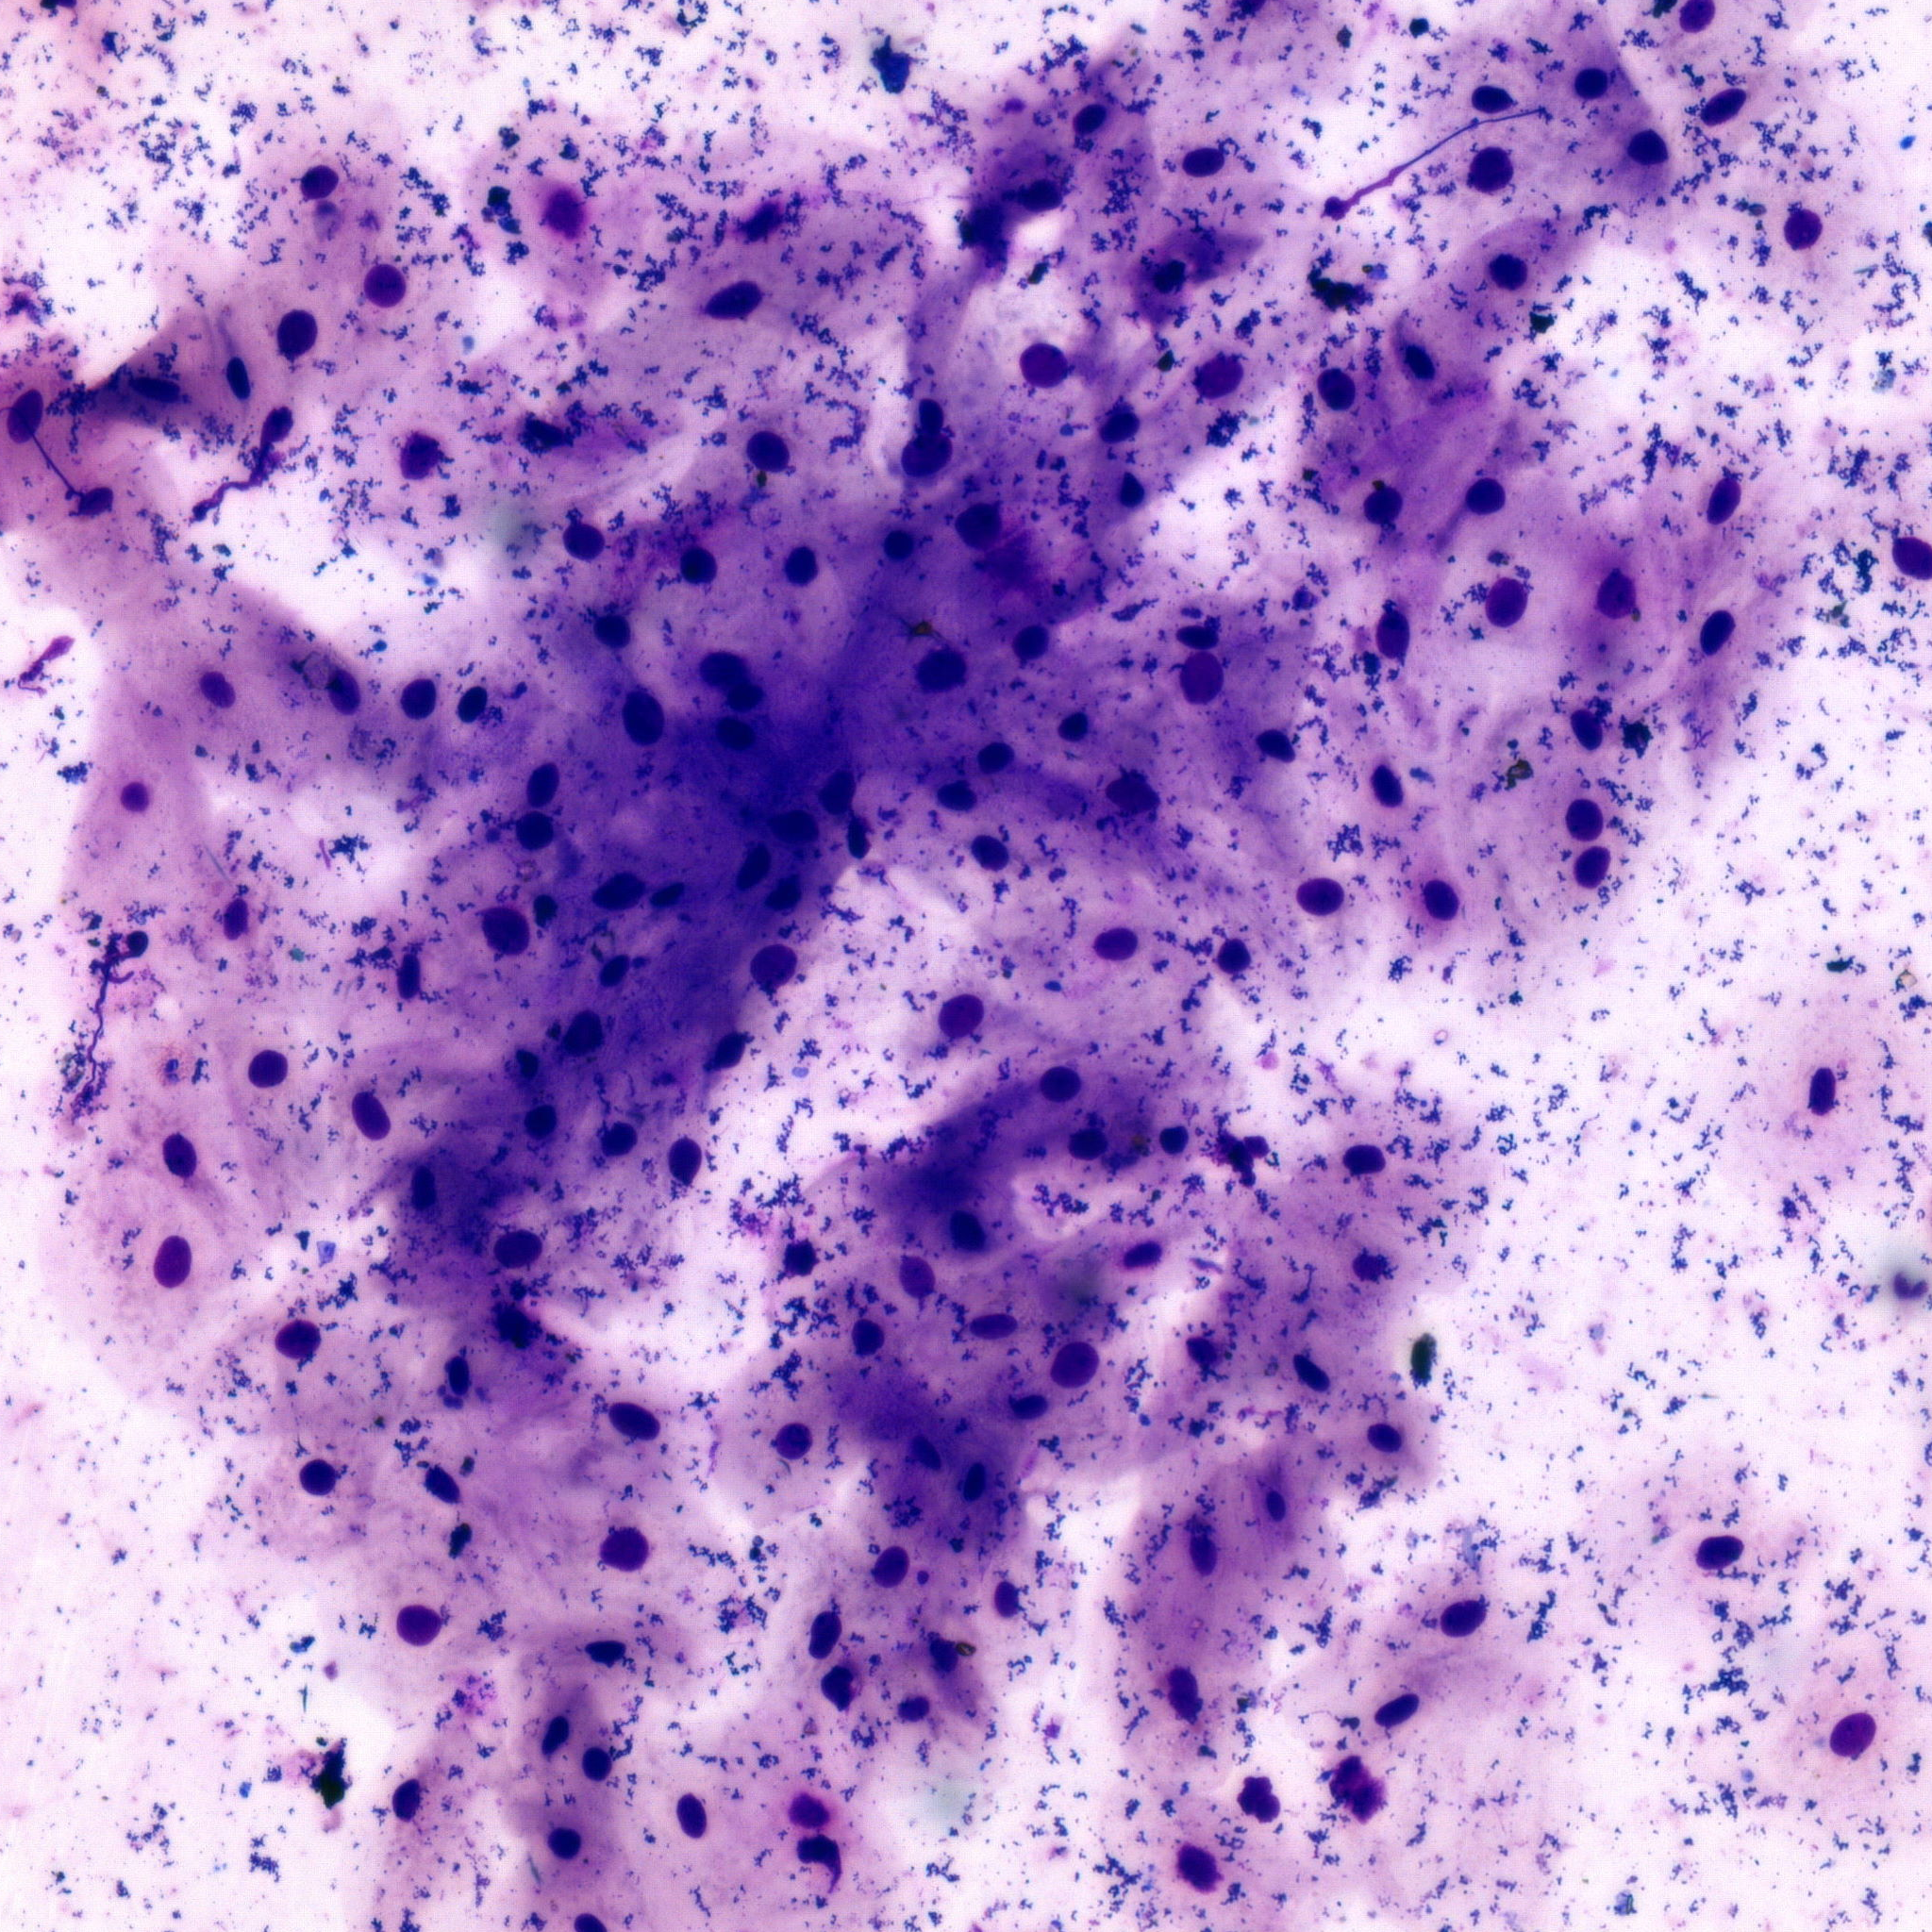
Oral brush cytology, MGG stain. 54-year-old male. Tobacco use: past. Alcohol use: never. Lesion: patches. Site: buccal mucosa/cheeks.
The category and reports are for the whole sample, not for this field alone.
Sample category I (scale I to IV): normal or benign squamous epithelial cells, no cytological atypia.
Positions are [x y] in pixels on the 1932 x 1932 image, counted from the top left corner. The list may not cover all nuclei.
Nuclei: [1697 17]; [1592 83]; [1492 100]; [1723 106]; [1090 123]; [1647 147]; [1204 161]; [1490 170]; [319 183]; [1040 196]; [564 212]; [1803 227]; [1507 271]; [1168 276]; [384 285]; [732 300]; [297 336]; [1419 362]; [1045 364]; [1218 376]; [1336 389]; [25 416]; [1119 422]; [767 452]; [423 455]; [925 457]; [1132 490]; [1484 496]; [1723 497]; [94 502]; [1383 505]; [978 526]; [583 539]; [899 545]; [1911 558]; [698 565]; [800 566]; [1618 594]; [1507 602]; [612 631]; [1392 633]; [1717 633]; [1030 644]; [941 669]; [1201 678]; [217 690]; [343 691]; [418 699]; [472 703]; [643 717]; [1074 726]; [1587 729]; [736 733]; [995 758]; [1387 785]; [542 785]; [837 792]; [1132 794]; [956 795]; [135 796]; [1584 820]; [794 828]; [534 831]; [990 853]; [1592 866]; [754 867]; [619 891]; [1320 897]; [1441 899]; [545 910]; [234 917]; [504 931]; [136 943]; [1115 944]; [1233 958]; [773 969]; [614 971]; [409 974]; [961 1017]; [582 1033]; [728 1051]; [526 1065]; [267 1068]; [1060 1083]; [371 1115]; [541 1122]; [617 1139]; [1174 1140]; [1088 1143]; [179 1157]; [1363 1160]; [685 1161]; [423 1188]; [967 1231]; [516 1249]; [1143 1255]; [800 1258]; [172 1261]; [1372 1266]; [917 1277]; [993 1325]; [868 1336]; [298 1341]; [1074 1364]; [1311 1371]; [1028 1407]; [633 1422]; [1384 1438]; [791 1442]; [925 1453]; [319 1476]; [974 1482]; [441 1484]; [1275 1505]; [625 1549]; [1203 1550]; [1719 1554]; [890 1566]; [1006 1598]; [1463 1616]; [420 1625]; [824 1632]; [604 1653]; [838 1688]; [1184 1695]; [913 1709]; [1397 1710]; [556 1735]; [1852 1735]; [597 1763]; [1258 1799]; [407 1799]; [809 1811]; [691 1815]; [564 1843]; [1199 1868]; [591 1922]
Original report on the patient: Normal.
Later read of this slide: Normal.